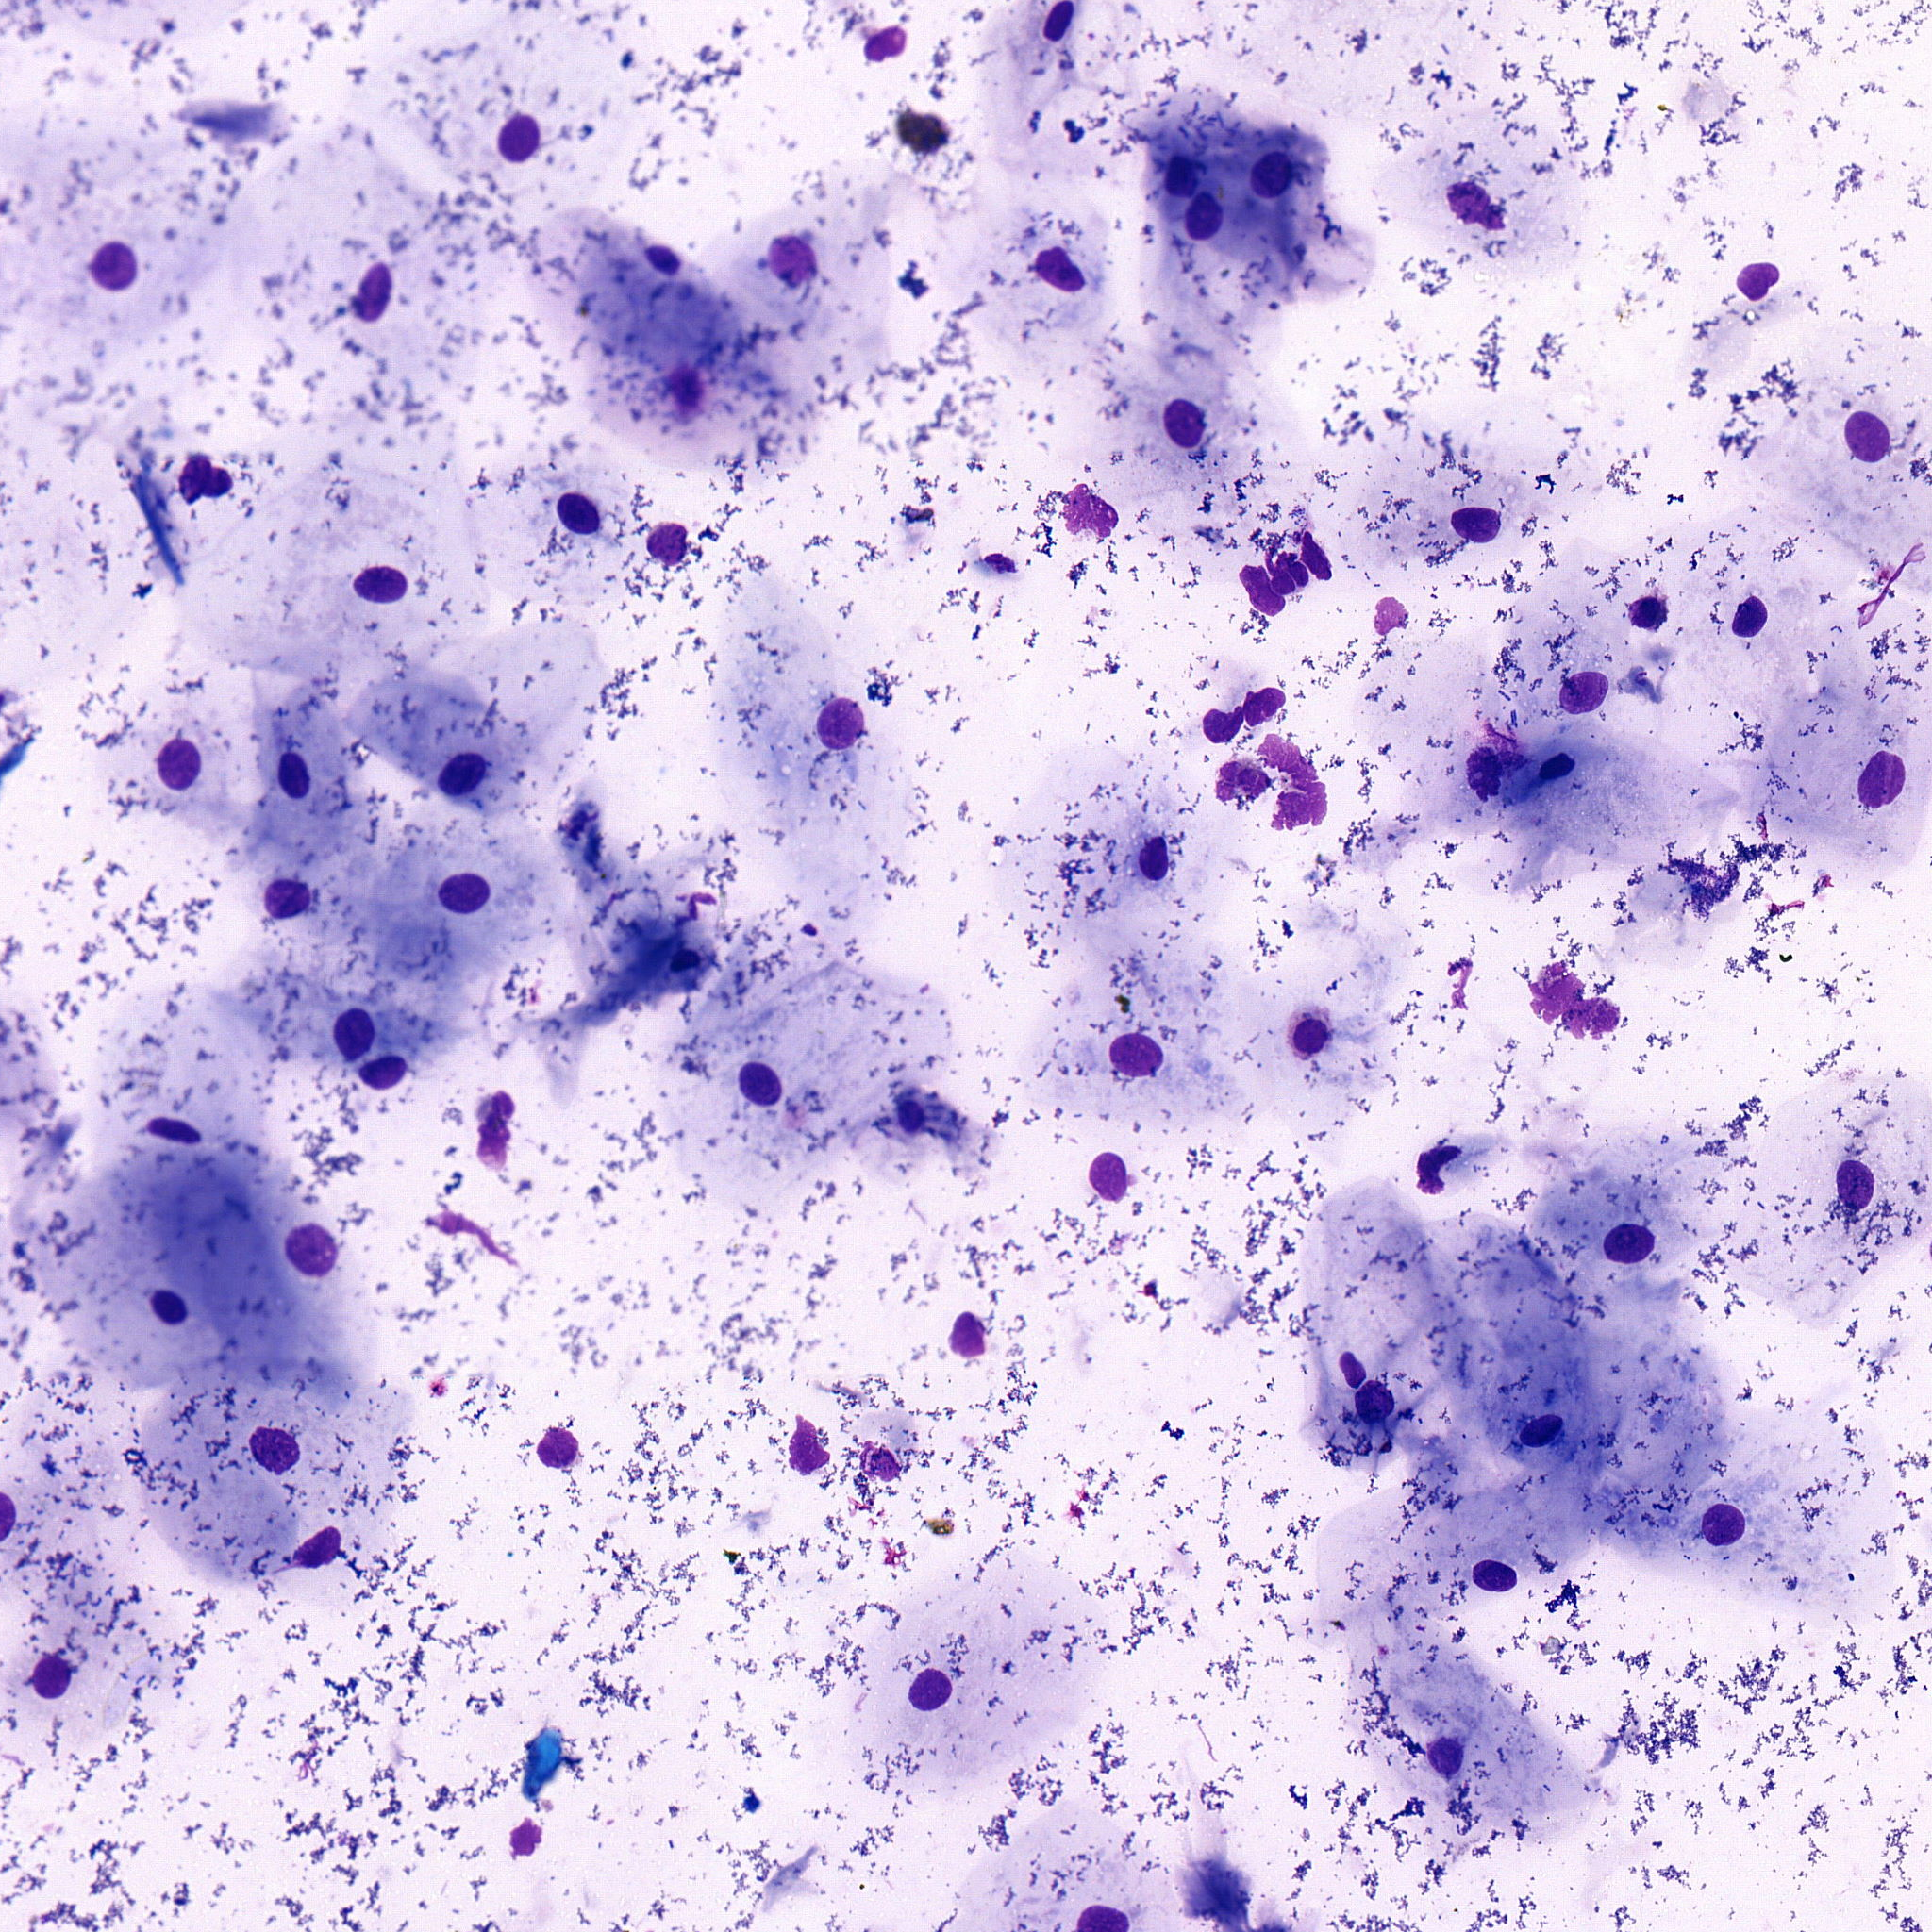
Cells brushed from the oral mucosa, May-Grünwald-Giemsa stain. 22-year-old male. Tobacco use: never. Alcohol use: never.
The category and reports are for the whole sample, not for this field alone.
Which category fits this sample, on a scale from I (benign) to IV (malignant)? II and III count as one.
Category I: normal or benign squamous epithelial cells, no cytological atypia.
First report, for the patient: Normal.
Second report, for this slide: Normal.
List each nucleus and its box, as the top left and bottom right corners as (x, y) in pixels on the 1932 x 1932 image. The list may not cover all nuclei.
Nuclei: (1042, 0), (1075, 42); (498, 112), (541, 163); (1249, 150), (1293, 200); (1164, 155), (1198, 199); (1183, 192), (1224, 241); (764, 235), (820, 289); (91, 242), (136, 291); (1033, 245), (1087, 293); (351, 262), (392, 322); (667, 366), (706, 412); (1163, 399), (1207, 449); (1843, 410), (1890, 461); (556, 491), (603, 535); (1450, 506), (1501, 543); (646, 520), (690, 568); (352, 565), (408, 605); (1629, 594), (1670, 633); (1731, 593), (1768, 639); (1559, 671), (1607, 715); (815, 696), (867, 749); (156, 739), (201, 793); (436, 751), (488, 798); (276, 752), (311, 800); (1857, 750), (1905, 809); (1138, 835), (1171, 882); (437, 872), (490, 914); (263, 879), (311, 921); (334, 1008), (375, 1060); (1291, 1018), (1329, 1054); (1108, 1032), (1164, 1077); (738, 1061), (781, 1107); (1088, 1152), (1127, 1203); (1838, 1158), (1875, 1211); (1603, 1224), (1656, 1265); (286, 1223), (338, 1277); (149, 1288), (189, 1325); (1355, 1378), (1395, 1424); (1520, 1413), (1562, 1449); (249, 1426), (300, 1474); (1701, 1503), (1747, 1546); (1472, 1558), (1519, 1592); (31, 1655), (70, 1699); (908, 1668), (953, 1714); (1425, 1736), (1465, 1779)